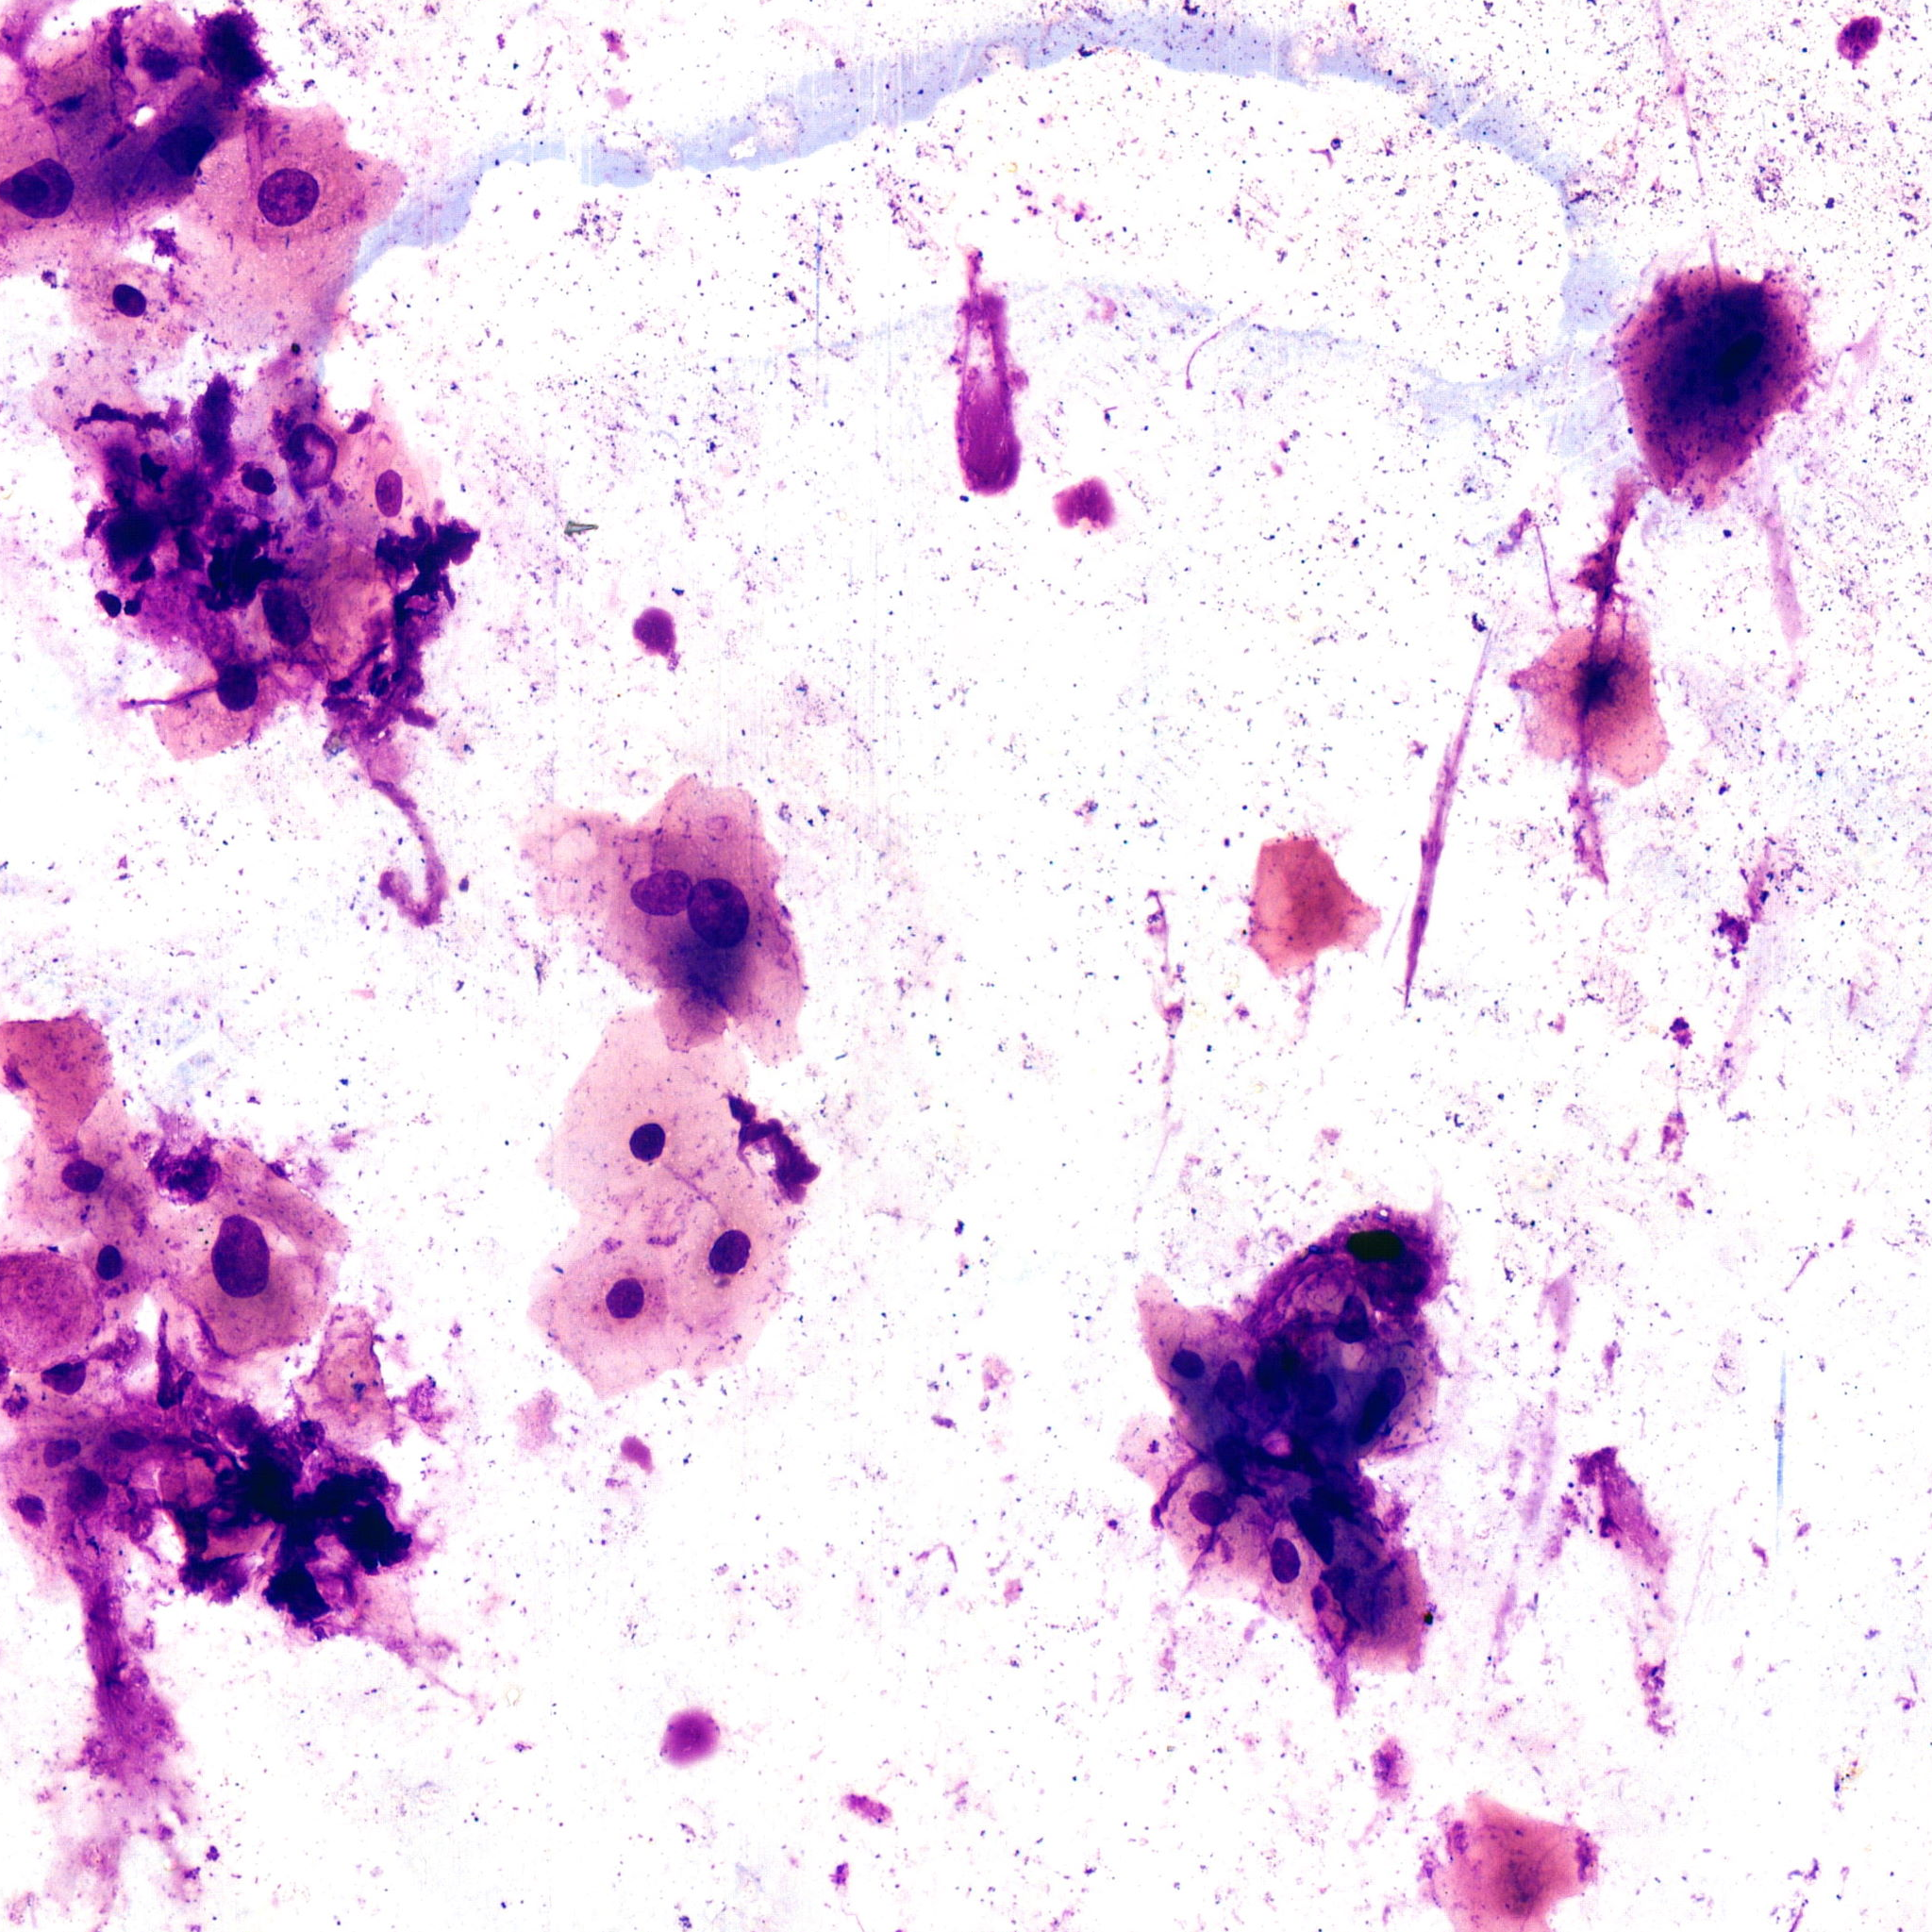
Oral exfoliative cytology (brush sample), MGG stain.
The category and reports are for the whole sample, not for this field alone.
Cytological category of the sample: IV of IV, malignant cells.
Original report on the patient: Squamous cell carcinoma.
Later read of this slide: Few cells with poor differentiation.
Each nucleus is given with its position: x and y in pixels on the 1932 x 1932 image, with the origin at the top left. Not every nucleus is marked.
Nuclei: x=159, y=63; x=43, y=190; x=287, y=197; x=129, y=300; x=1740, y=356; x=388, y=492; x=287, y=617; x=236, y=686; x=661, y=892; x=717, y=913; x=647, y=1141; x=82, y=1176; x=1374, y=1245; x=728, y=1251; x=240, y=1256; x=109, y=1262; x=1412, y=1272; x=624, y=1298; x=1352, y=1318; x=1187, y=1362; x=1265, y=1372; x=1232, y=1383; x=1319, y=1392; x=128, y=1439; x=62, y=1453; x=86, y=1493; x=1207, y=1508; x=1284, y=1559